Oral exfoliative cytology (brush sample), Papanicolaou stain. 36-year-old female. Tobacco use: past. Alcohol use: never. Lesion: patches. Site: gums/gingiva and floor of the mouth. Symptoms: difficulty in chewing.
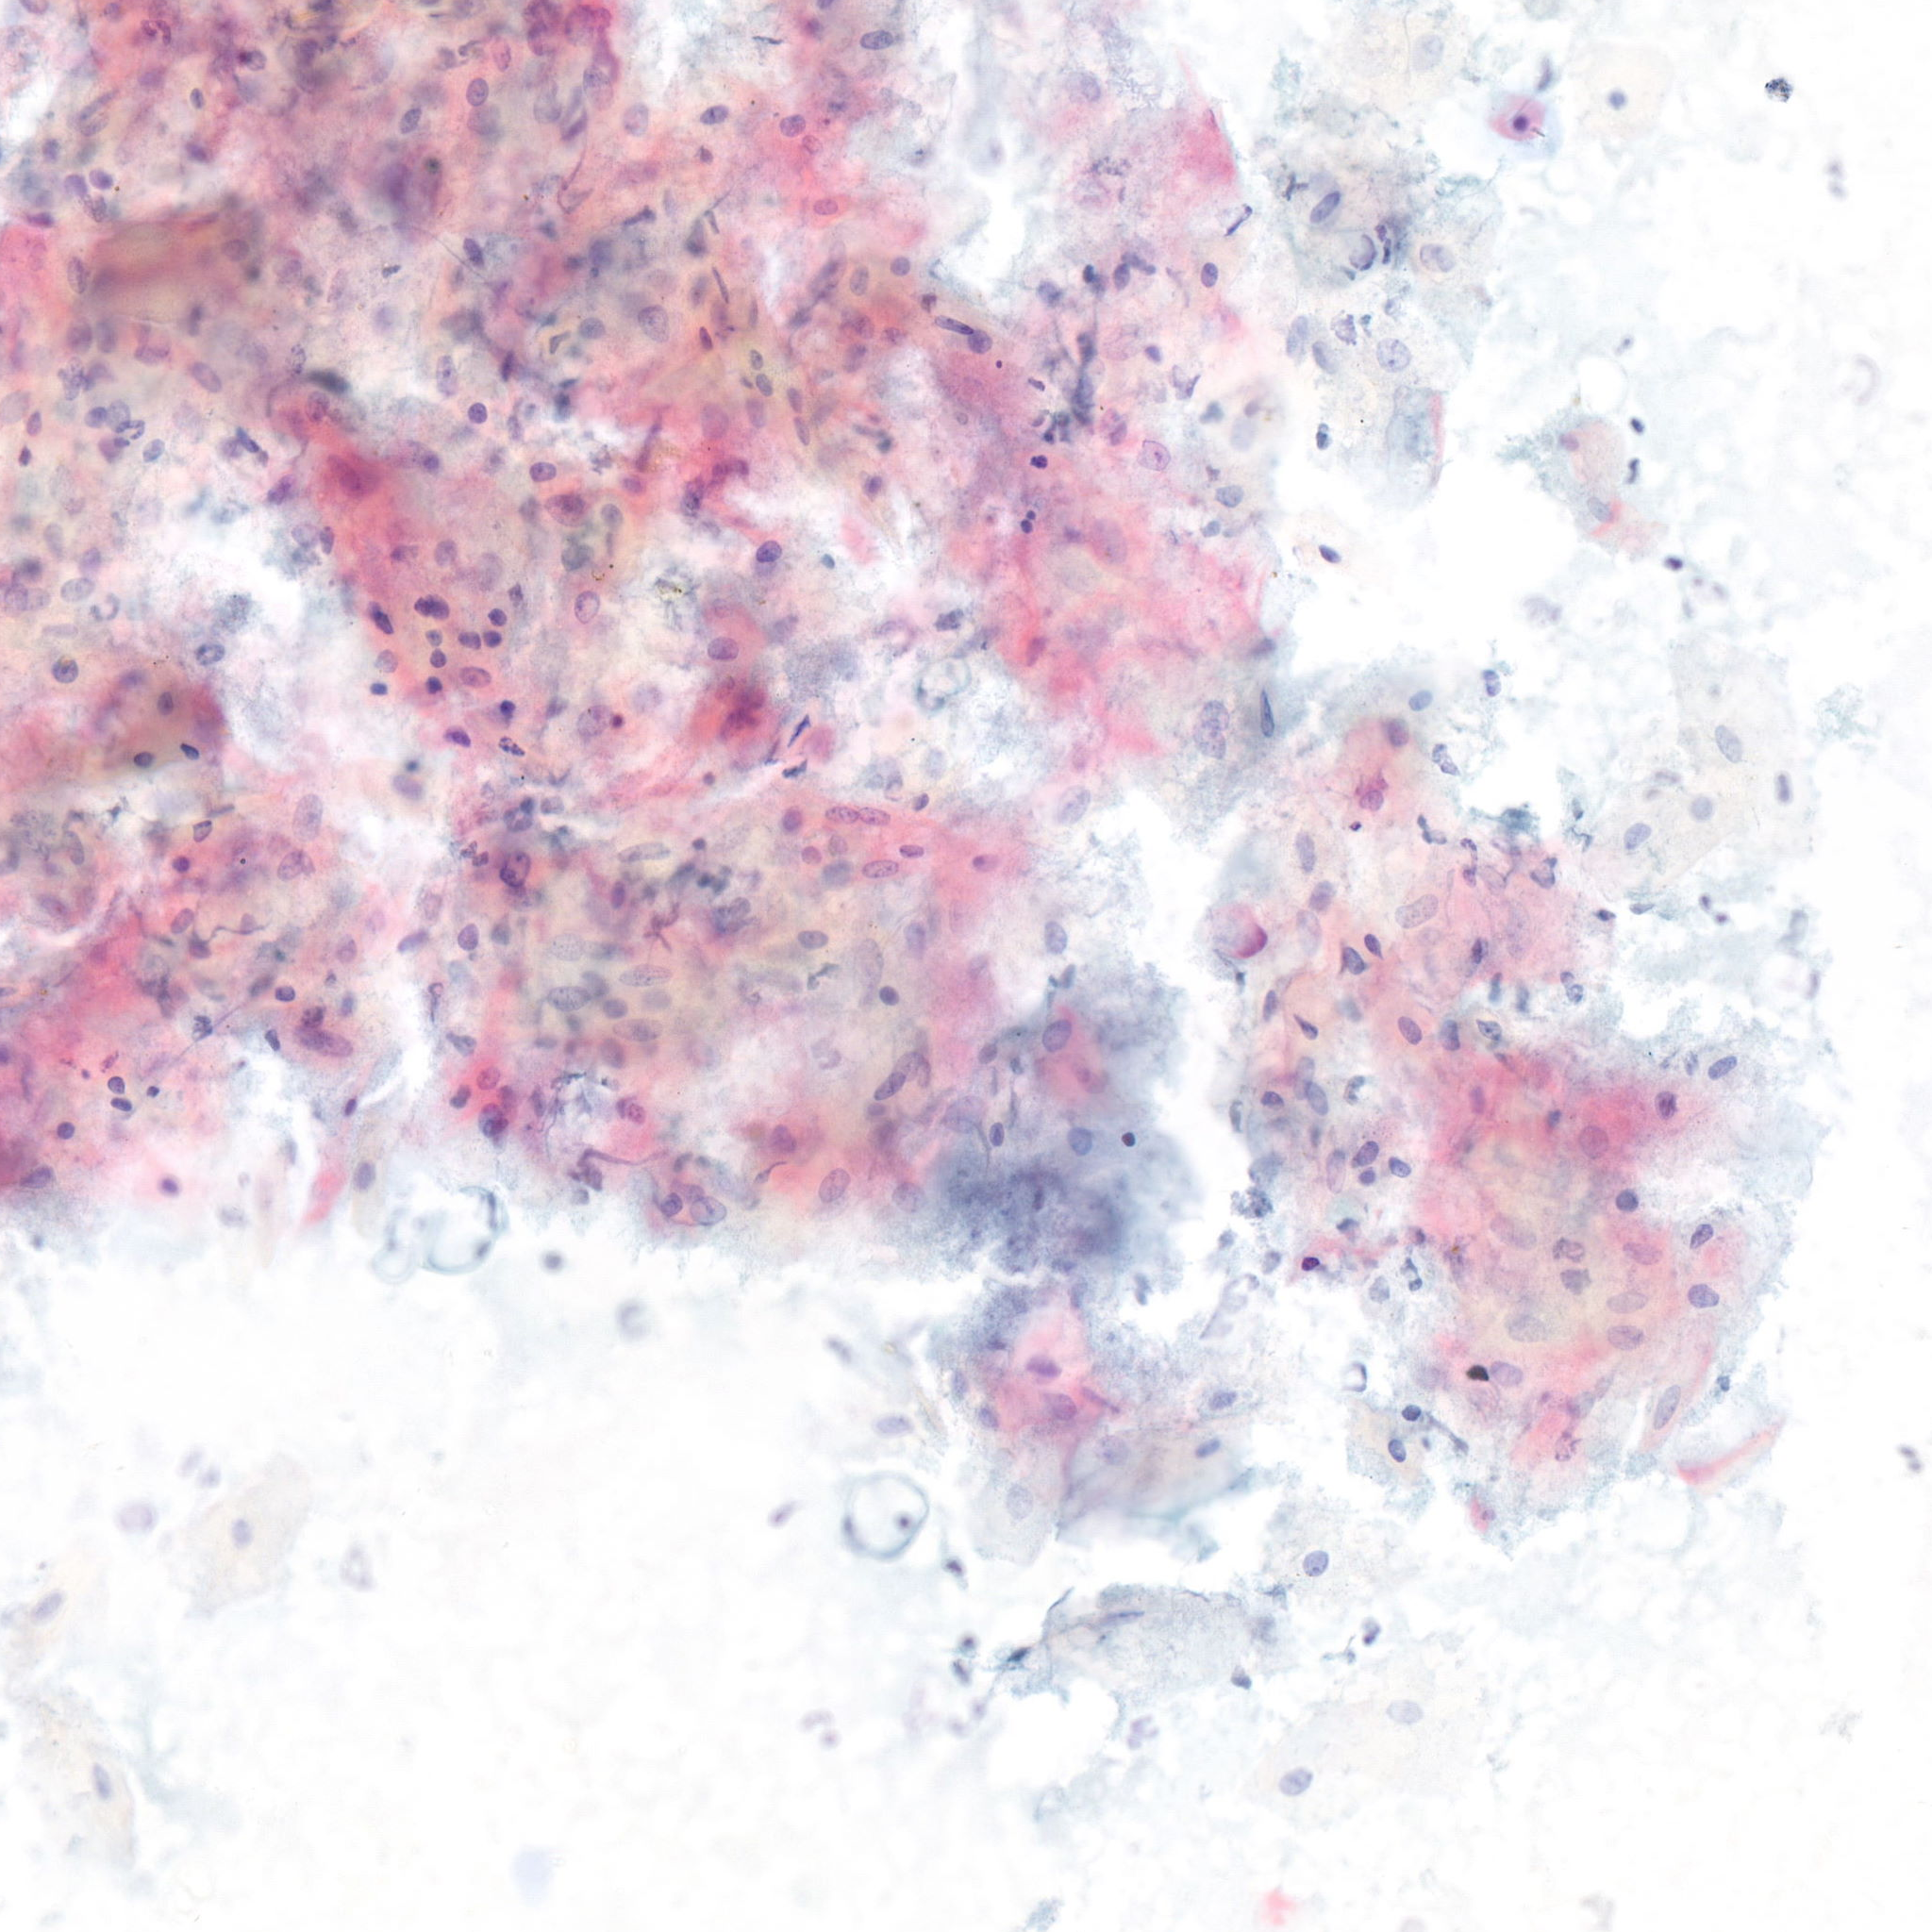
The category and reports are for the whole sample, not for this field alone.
Cytological category of the sample: II or III of IV, changes from mild to suspicious, short of a definite malignant diagnosis.
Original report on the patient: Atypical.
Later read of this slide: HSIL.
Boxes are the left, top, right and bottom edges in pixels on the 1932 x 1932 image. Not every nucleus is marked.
Nuclei: left=816, top=0, right=835, bottom=11; left=467, top=78, right=488, bottom=106; left=779, top=113, right=805, bottom=137; left=42, top=139, right=59, bottom=160; left=88, top=170, right=114, bottom=191; left=812, top=198, right=840, bottom=216; left=463, top=237, right=484, bottom=266; left=223, top=239, right=251, bottom=266; left=589, top=238, right=612, bottom=275; left=1122, top=253, right=1156, bottom=274; left=890, top=256, right=910, bottom=275; left=1082, top=264, right=1098, bottom=284; left=1200, top=262, right=1219, bottom=287; left=1115, top=265, right=1128, bottom=290; left=849, top=266, right=869, bottom=294; left=1036, top=280, right=1063, bottom=305; left=934, top=316, right=972, bottom=336; left=842, top=343, right=868, bottom=372; left=467, top=402, right=488, bottom=425; left=701, top=404, right=729, bottom=440; left=529, top=461, right=556, bottom=483; left=863, top=475, right=884, bottom=497; left=548, top=492, right=588, bottom=526; left=755, top=540, right=781, bottom=564; left=414, top=595, right=448, bottom=619; left=368, top=602, right=393, bottom=635; left=934, top=609, right=963, bottom=630; left=426, top=629, right=442, bottom=647; left=483, top=629, right=502, bottom=647; left=458, top=632, right=481, bottom=649; left=708, top=637, right=738, bottom=660; left=429, top=650, right=446, bottom=668; left=375, top=649, right=398, bottom=673; left=459, top=666, right=491, bottom=687; left=425, top=675, right=442, bottom=694; left=369, top=681, right=388, bottom=695; left=157, top=691, right=175, bottom=714; left=499, top=700, right=515, bottom=719; left=443, top=728, right=471, bottom=746; left=133, top=751, right=155, bottom=768; left=391, top=772, right=424, bottom=800; left=781, top=807, right=804, bottom=833; left=192, top=820, right=213, bottom=841; left=691, top=838, right=706, bottom=851; left=899, top=843, right=925, bottom=858; left=1294, top=833, right=1316, bottom=873; left=801, top=845, right=822, bottom=864; left=972, top=854, right=1001, bottom=873; left=171, top=856, right=191, bottom=874; left=277, top=849, right=312, bottom=880; left=862, top=859, right=898, bottom=879; left=499, top=853, right=531, bottom=891; left=821, top=860, right=853, bottom=887; left=610, top=881, right=627, bottom=908; left=1307, top=881, right=1335, bottom=912; left=169, top=908, right=195, bottom=935; left=457, top=924, right=479, bottom=953; left=797, top=929, right=827, bottom=950; left=187, top=932, right=209, bottom=958; left=1471, top=939, right=1486, bottom=964; left=275, top=985, right=295, bottom=1002; left=1262, top=990, right=1279, bottom=1020; left=603, top=998, right=627, bottom=1019; left=301, top=1006, right=325, bottom=1028; left=1397, top=1016, right=1423, bottom=1044; left=1042, top=1019, right=1073, bottom=1052; left=1440, top=1020, right=1460, bottom=1051; left=533, top=1035, right=558, bottom=1049; left=444, top=1032, right=476, bottom=1055; left=599, top=1039, right=625, bottom=1068; left=978, top=1042, right=998, bottom=1064; left=900, top=1053, right=929, bottom=1085; left=475, top=1066, right=501, bottom=1090; left=873, top=1069, right=908, bottom=1100; left=449, top=1085, right=471, bottom=1108; left=1304, top=1079, right=1328, bottom=1114; left=1470, top=1087, right=1486, bottom=1114; left=1547, top=1108, right=1561, bottom=1129; left=56, top=1122, right=75, bottom=1140; left=769, top=1124, right=797, bottom=1155; left=1067, top=1126, right=1093, bottom=1155; left=1578, top=1125, right=1609, bottom=1159; left=1352, top=1140, right=1379, bottom=1166; left=1388, top=1157, right=1411, bottom=1176; left=354, top=1161, right=376, bottom=1190; left=818, top=1168, right=851, bottom=1206; left=1615, top=1189, right=1639, bottom=1211; left=658, top=1193, right=683, bottom=1218; left=1553, top=1239, right=1585, bottom=1261; left=1622, top=1241, right=1662, bottom=1264; left=1560, top=1267, right=1590, bottom=1292; left=1687, top=1283, right=1719, bottom=1307; left=1607, top=1291, right=1647, bottom=1313; left=1607, top=1324, right=1643, bottom=1350; left=1026, top=1355, right=1061, bottom=1378; left=1491, top=1362, right=1523, bottom=1387